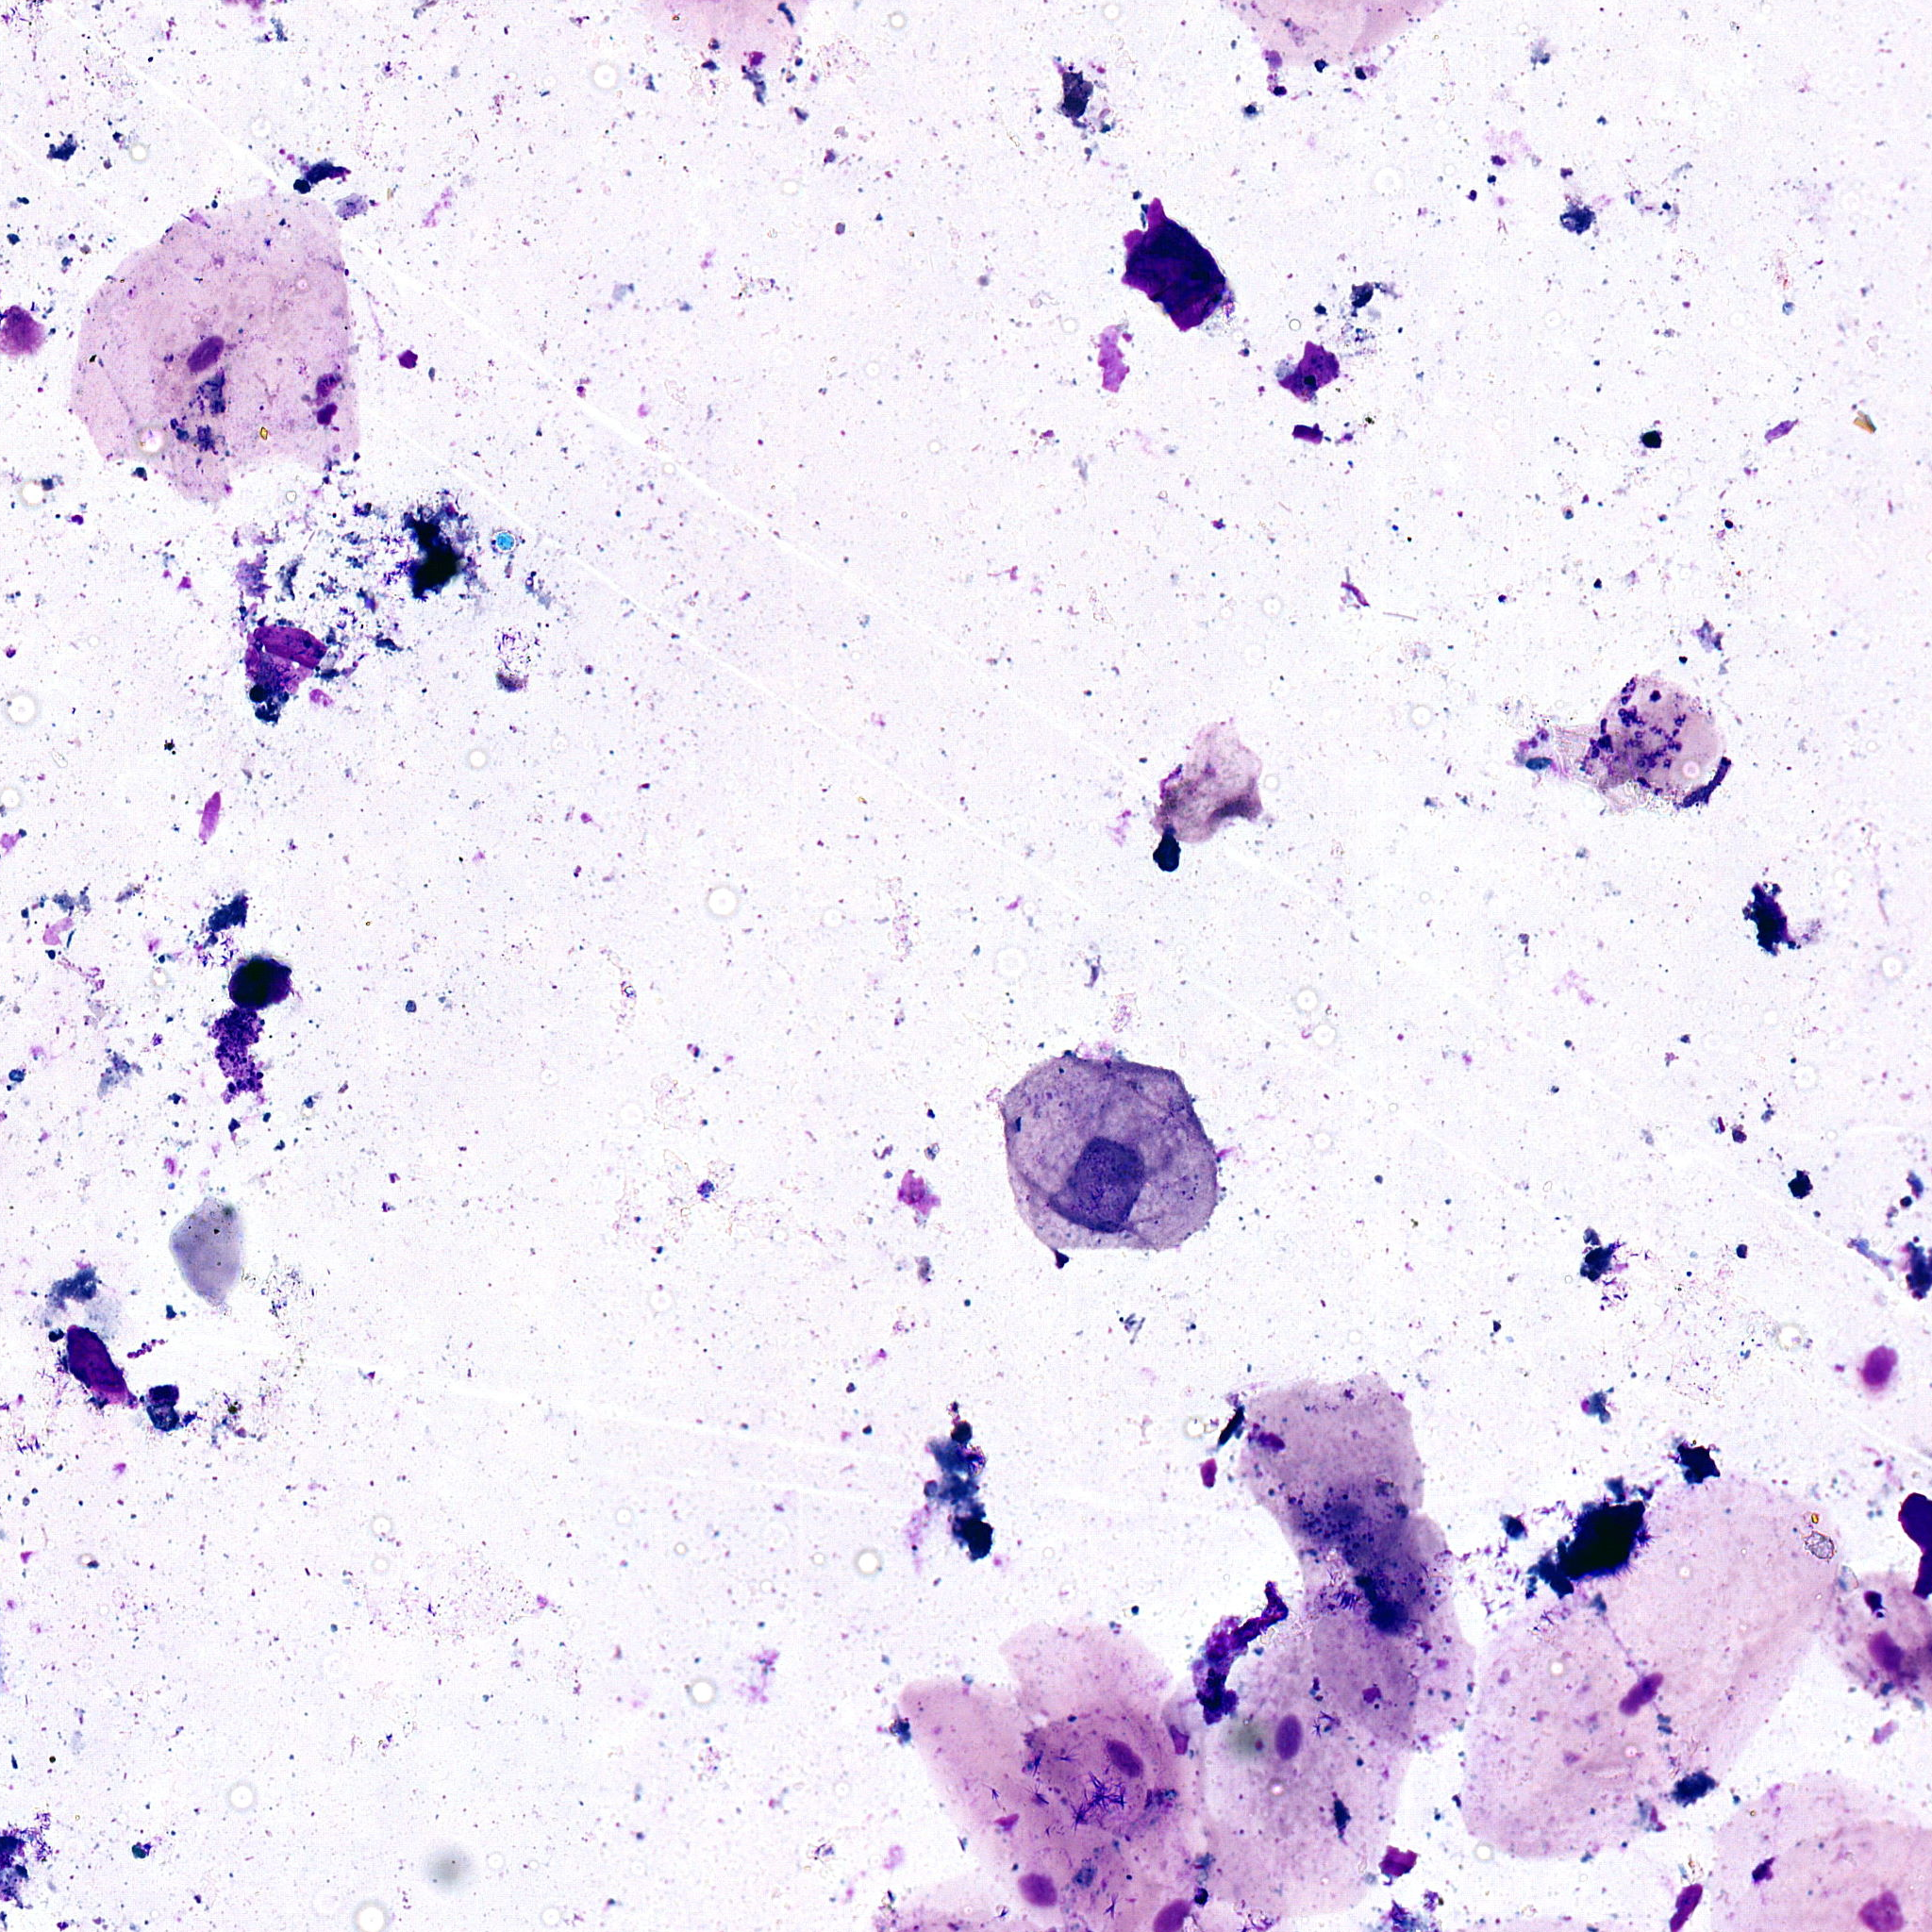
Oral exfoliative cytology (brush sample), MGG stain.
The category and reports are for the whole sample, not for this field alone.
Sample category I (scale I to IV): benign squamous cells without atypia.
Patient's initial cytology report: Normal.
Review of this slide: NILM.
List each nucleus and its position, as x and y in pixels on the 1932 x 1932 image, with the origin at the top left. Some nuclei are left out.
Nuclei: x=207, y=354; x=1390, y=1616; x=1885, y=1651; x=1641, y=1693; x=1289, y=1738; x=1124, y=1757; x=1038, y=1891; x=1881, y=1911; x=1172, y=1915